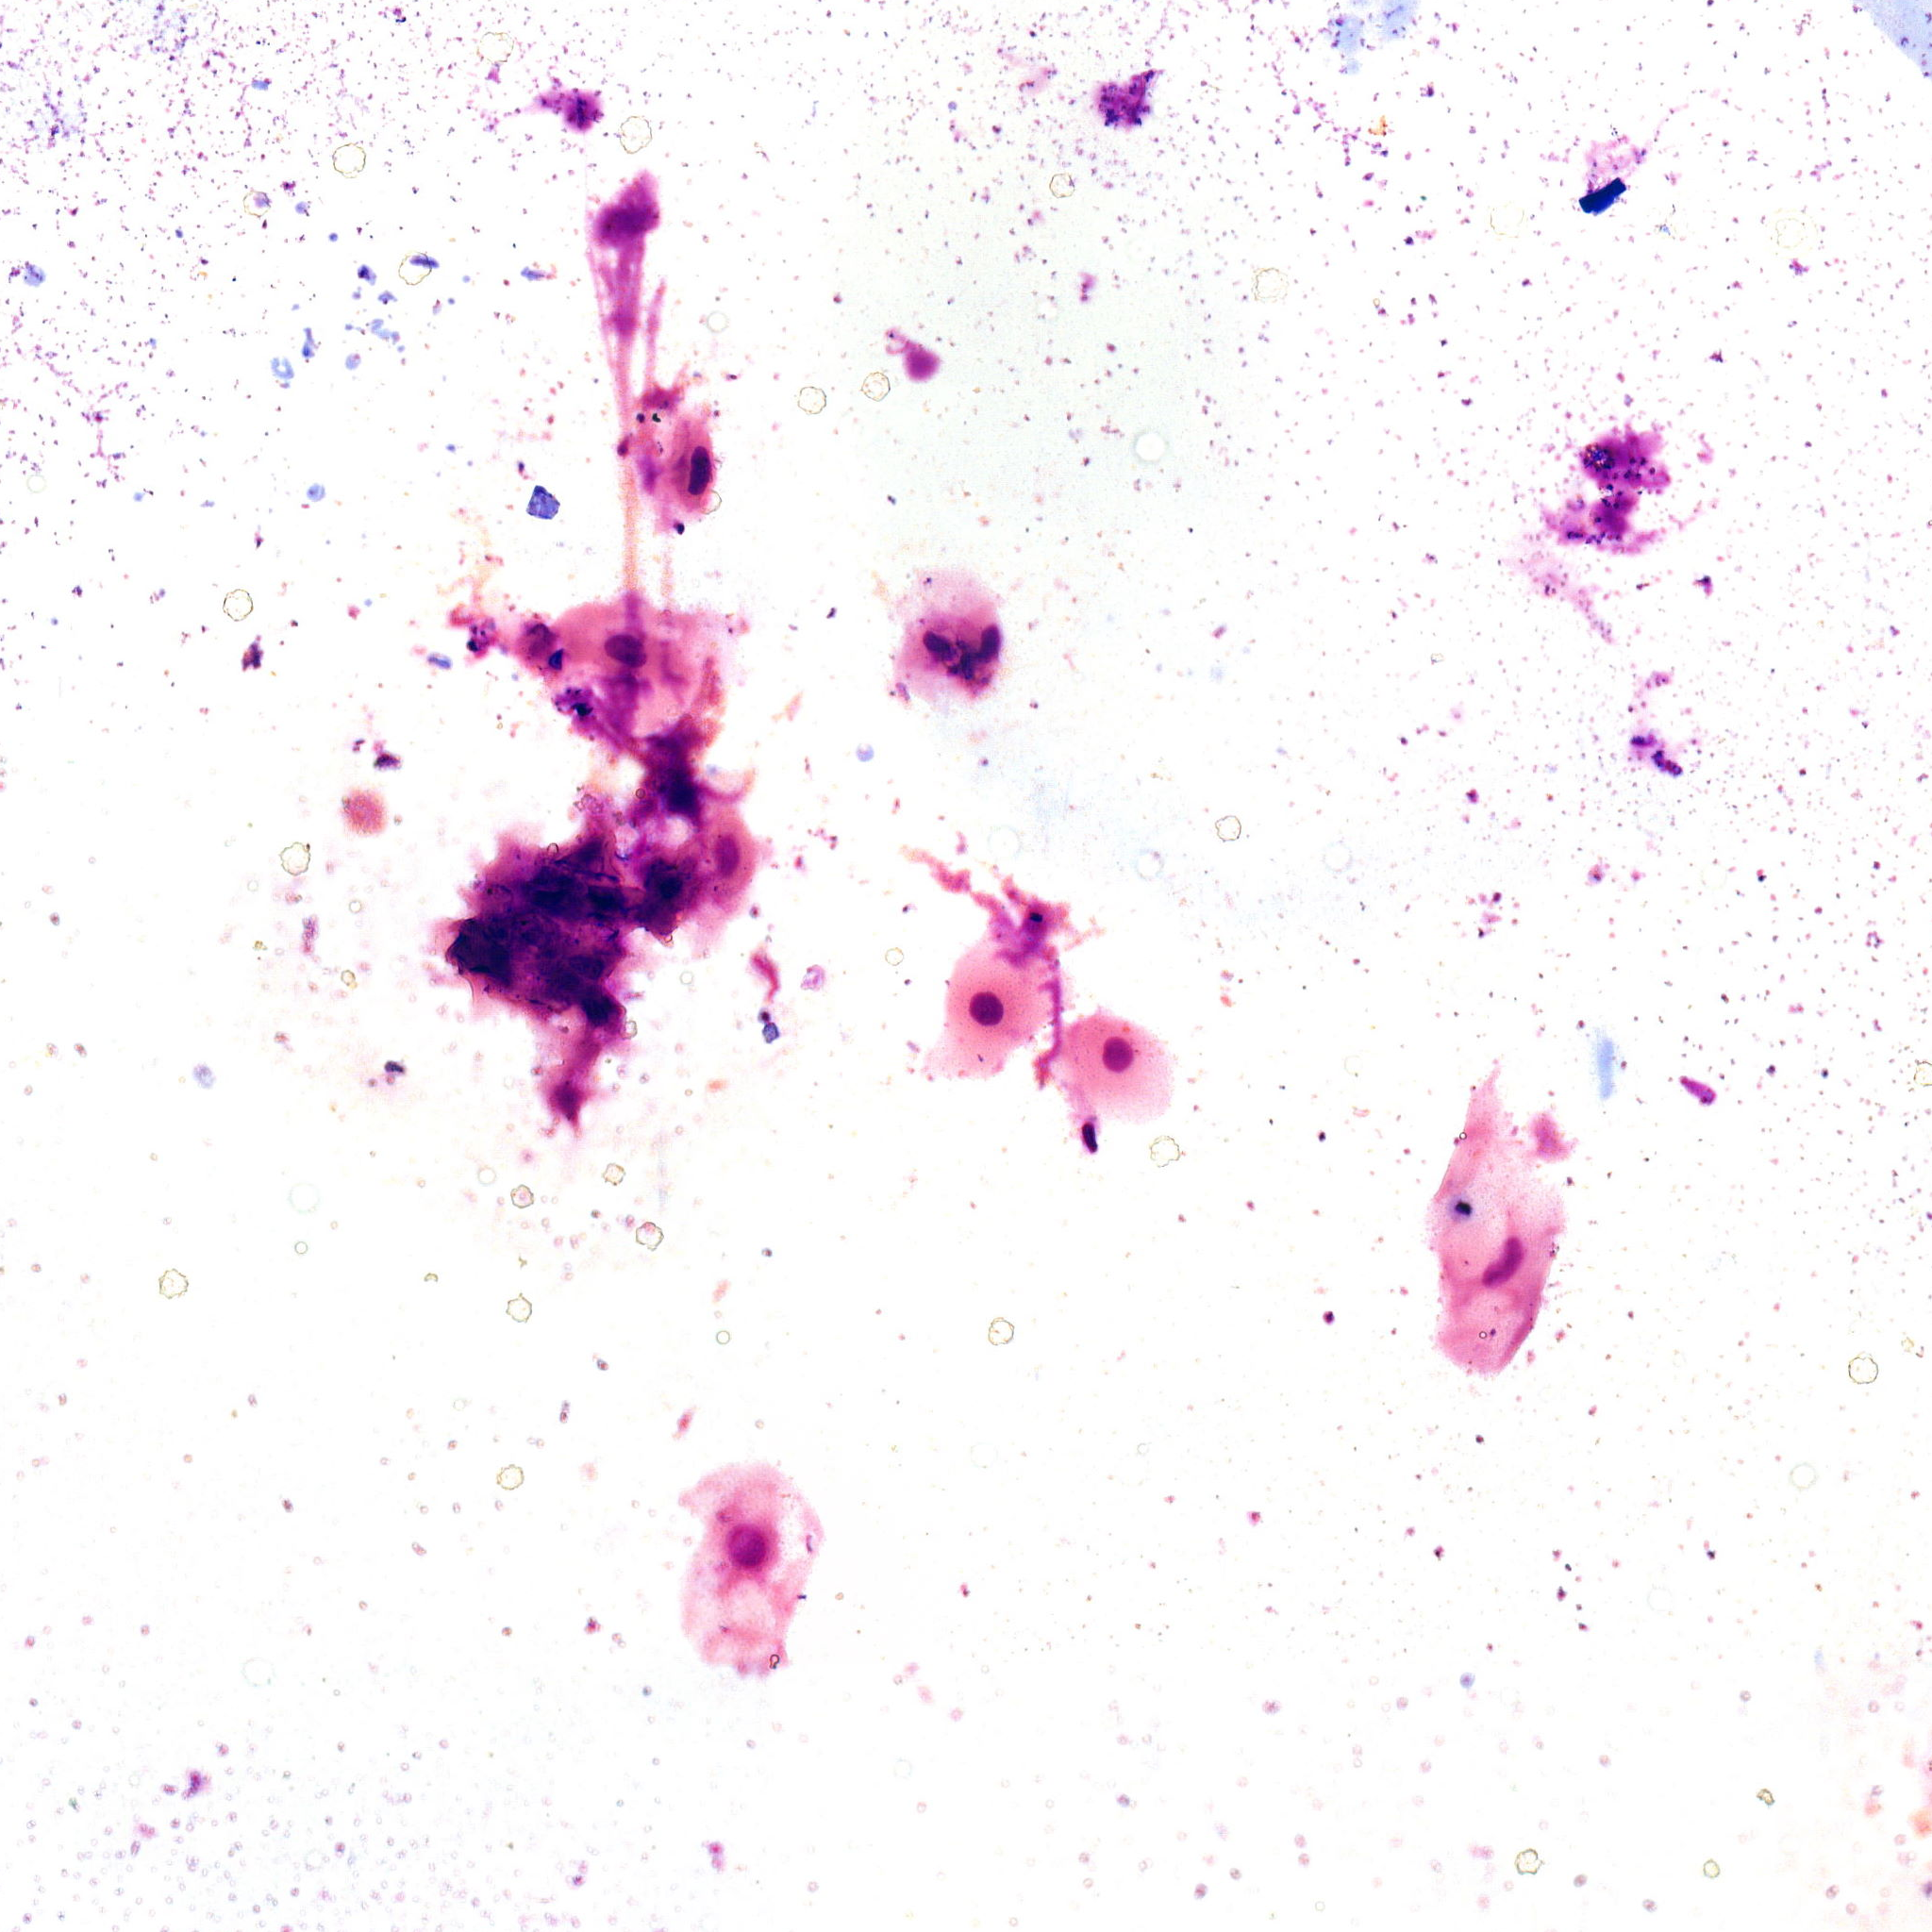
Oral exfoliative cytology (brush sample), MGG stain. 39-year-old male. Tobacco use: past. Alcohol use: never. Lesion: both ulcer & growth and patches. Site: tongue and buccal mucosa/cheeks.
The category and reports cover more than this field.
Cytological category of the sample: IV of IV, malignant cells.
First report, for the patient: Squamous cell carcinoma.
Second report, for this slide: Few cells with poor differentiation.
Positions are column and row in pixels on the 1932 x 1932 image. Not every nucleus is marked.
Nuclei: column 700, row 470; column 625, row 650; column 986, row 1008; column 1117, row 1054; column 1502, row 1261; column 746, row 1547